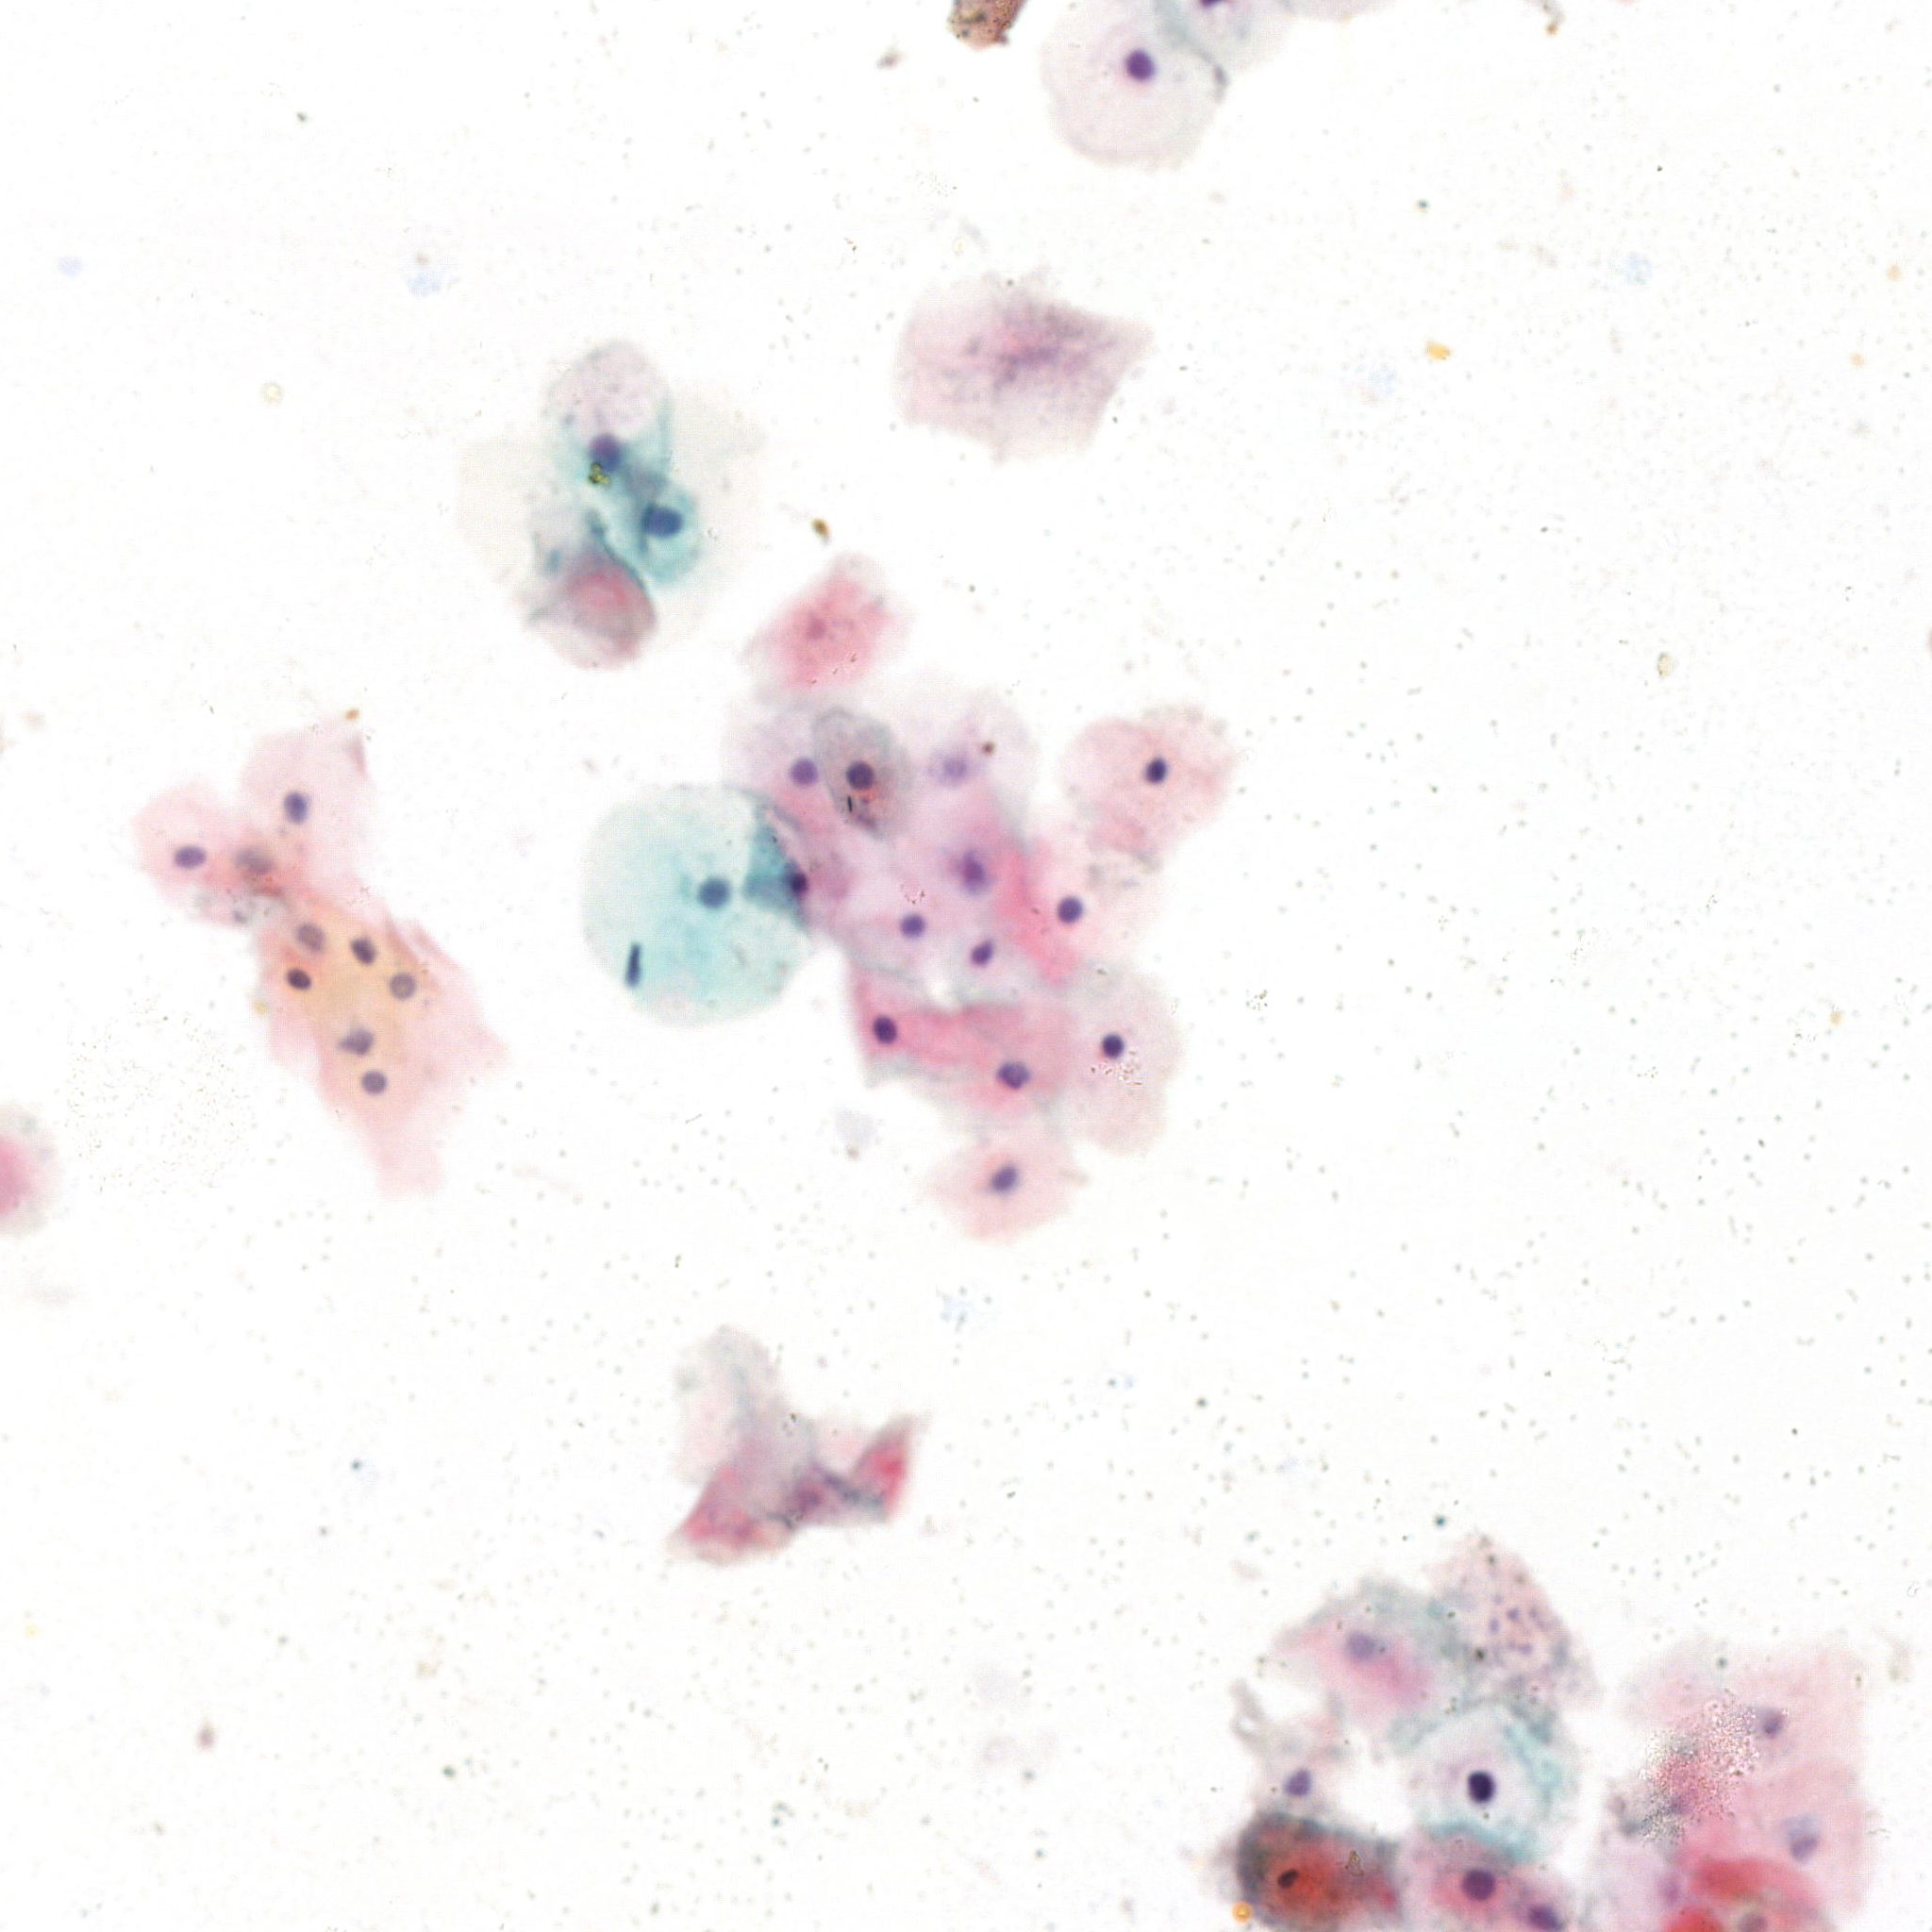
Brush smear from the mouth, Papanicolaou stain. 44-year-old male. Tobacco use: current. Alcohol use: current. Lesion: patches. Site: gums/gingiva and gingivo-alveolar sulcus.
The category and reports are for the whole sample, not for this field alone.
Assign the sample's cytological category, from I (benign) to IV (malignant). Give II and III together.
Category I: benign squamous cells without atypia.
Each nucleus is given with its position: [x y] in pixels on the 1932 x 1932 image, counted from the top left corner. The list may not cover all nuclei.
Nuclei: [1139 65]; [606 453]; [663 522]; [816 625]; [957 764]; [1157 771]; [804 772]; [860 777]; [296 809]; [190 858]; [972 872]; [799 885]; [714 895]; [1069 910]; [913 927]; [314 937]; [365 951]; [982 954]; [298 979]; [402 986]; [885 1029]; [357 1042]; [1114 1047]; [1014 1076]; [374 1083]; [1004 1178]; [1481 1787]; [1479 1884]
Patient's initial cytology report: Absence of atypical or abnormal cells.
Review of this slide: Normal.